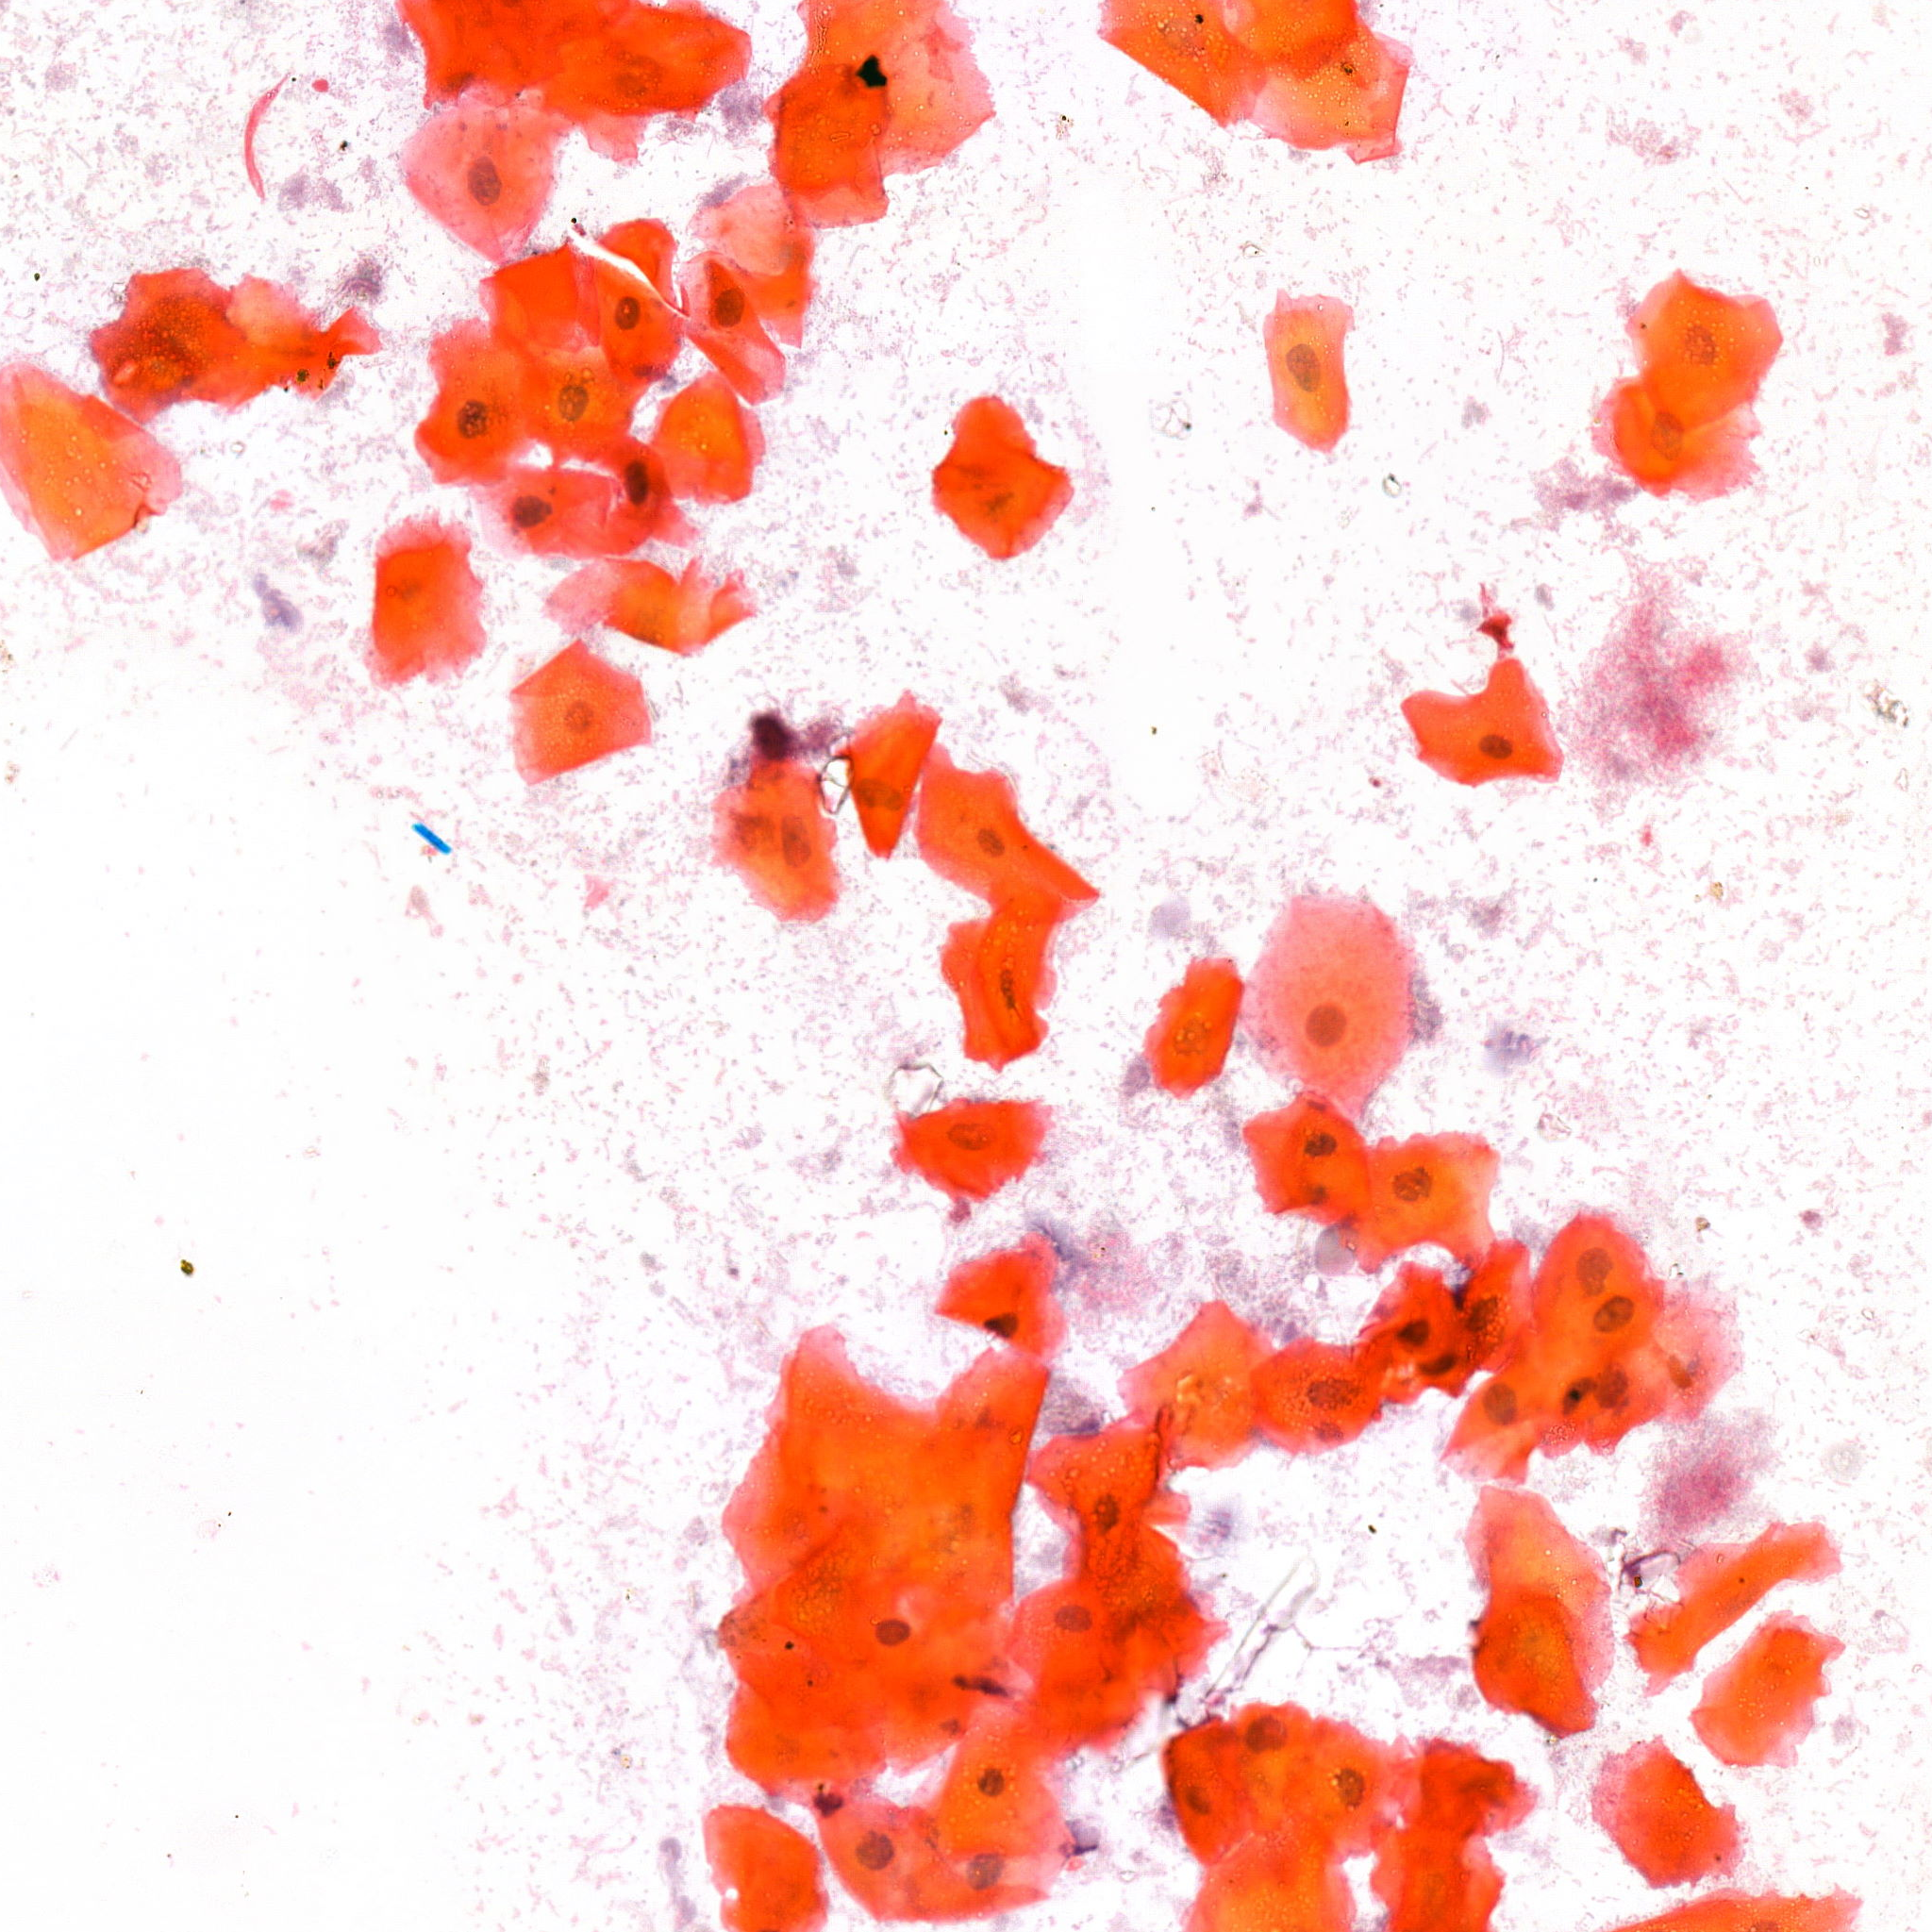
Oral brush cytology, Pap stain.
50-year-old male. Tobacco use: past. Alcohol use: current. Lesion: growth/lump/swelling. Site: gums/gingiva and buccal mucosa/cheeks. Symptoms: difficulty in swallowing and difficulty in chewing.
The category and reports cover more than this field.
The sample was graded category I on a scale from I to IV: normal or benign squamous epithelial cells, no cytological atypia.
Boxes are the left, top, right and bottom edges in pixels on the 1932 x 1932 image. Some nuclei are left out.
Nuclei: left=468, top=157, right=502, bottom=205; left=711, top=289, right=744, bottom=328; left=614, top=297, right=641, bottom=331; left=1684, top=323, right=1719, bottom=366; left=1286, top=345, right=1320, bottom=391; left=557, top=387, right=587, bottom=423; left=458, top=401, right=490, bottom=440; left=1653, top=411, right=1684, bottom=460; left=624, top=461, right=646, bottom=503; left=510, top=495, right=552, bottom=529; left=565, top=700, right=593, bottom=734; left=1477, top=735, right=1513, bottom=760; left=858, top=779, right=902, bottom=810; left=779, top=816, right=811, bottom=865; left=977, top=828, right=1005, bottom=858; left=1305, top=1004, right=1346, bottom=1045; left=1174, top=1020, right=1212, bottom=1057; left=949, top=1124, right=995, bottom=1150; left=1303, top=1132, right=1339, bottom=1158; left=1393, top=1169, right=1430, bottom=1200; left=1575, top=1247, right=1611, bottom=1294; left=1592, top=1299, right=1636, bottom=1332; left=986, top=1314, right=1019, bottom=1337; left=1396, top=1319, right=1430, bottom=1348; left=1308, top=1379, right=1359, bottom=1407; left=1483, top=1384, right=1517, bottom=1426; left=1092, top=1497, right=1122, bottom=1534; left=1056, top=1605, right=1092, bottom=1632; left=874, top=1619, right=910, bottom=1645; left=1245, top=1716, right=1287, bottom=1750; left=976, top=1768, right=1005, bottom=1797; left=1335, top=1768, right=1367, bottom=1807; left=1183, top=1783, right=1211, bottom=1814; left=856, top=1830, right=895, bottom=1869; left=967, top=1854, right=1003, bottom=1890
First report, for the patient: Focal dense lymphocytic infiltrate with fibrosis.
Second report, for this slide: Normal, uneven smear.